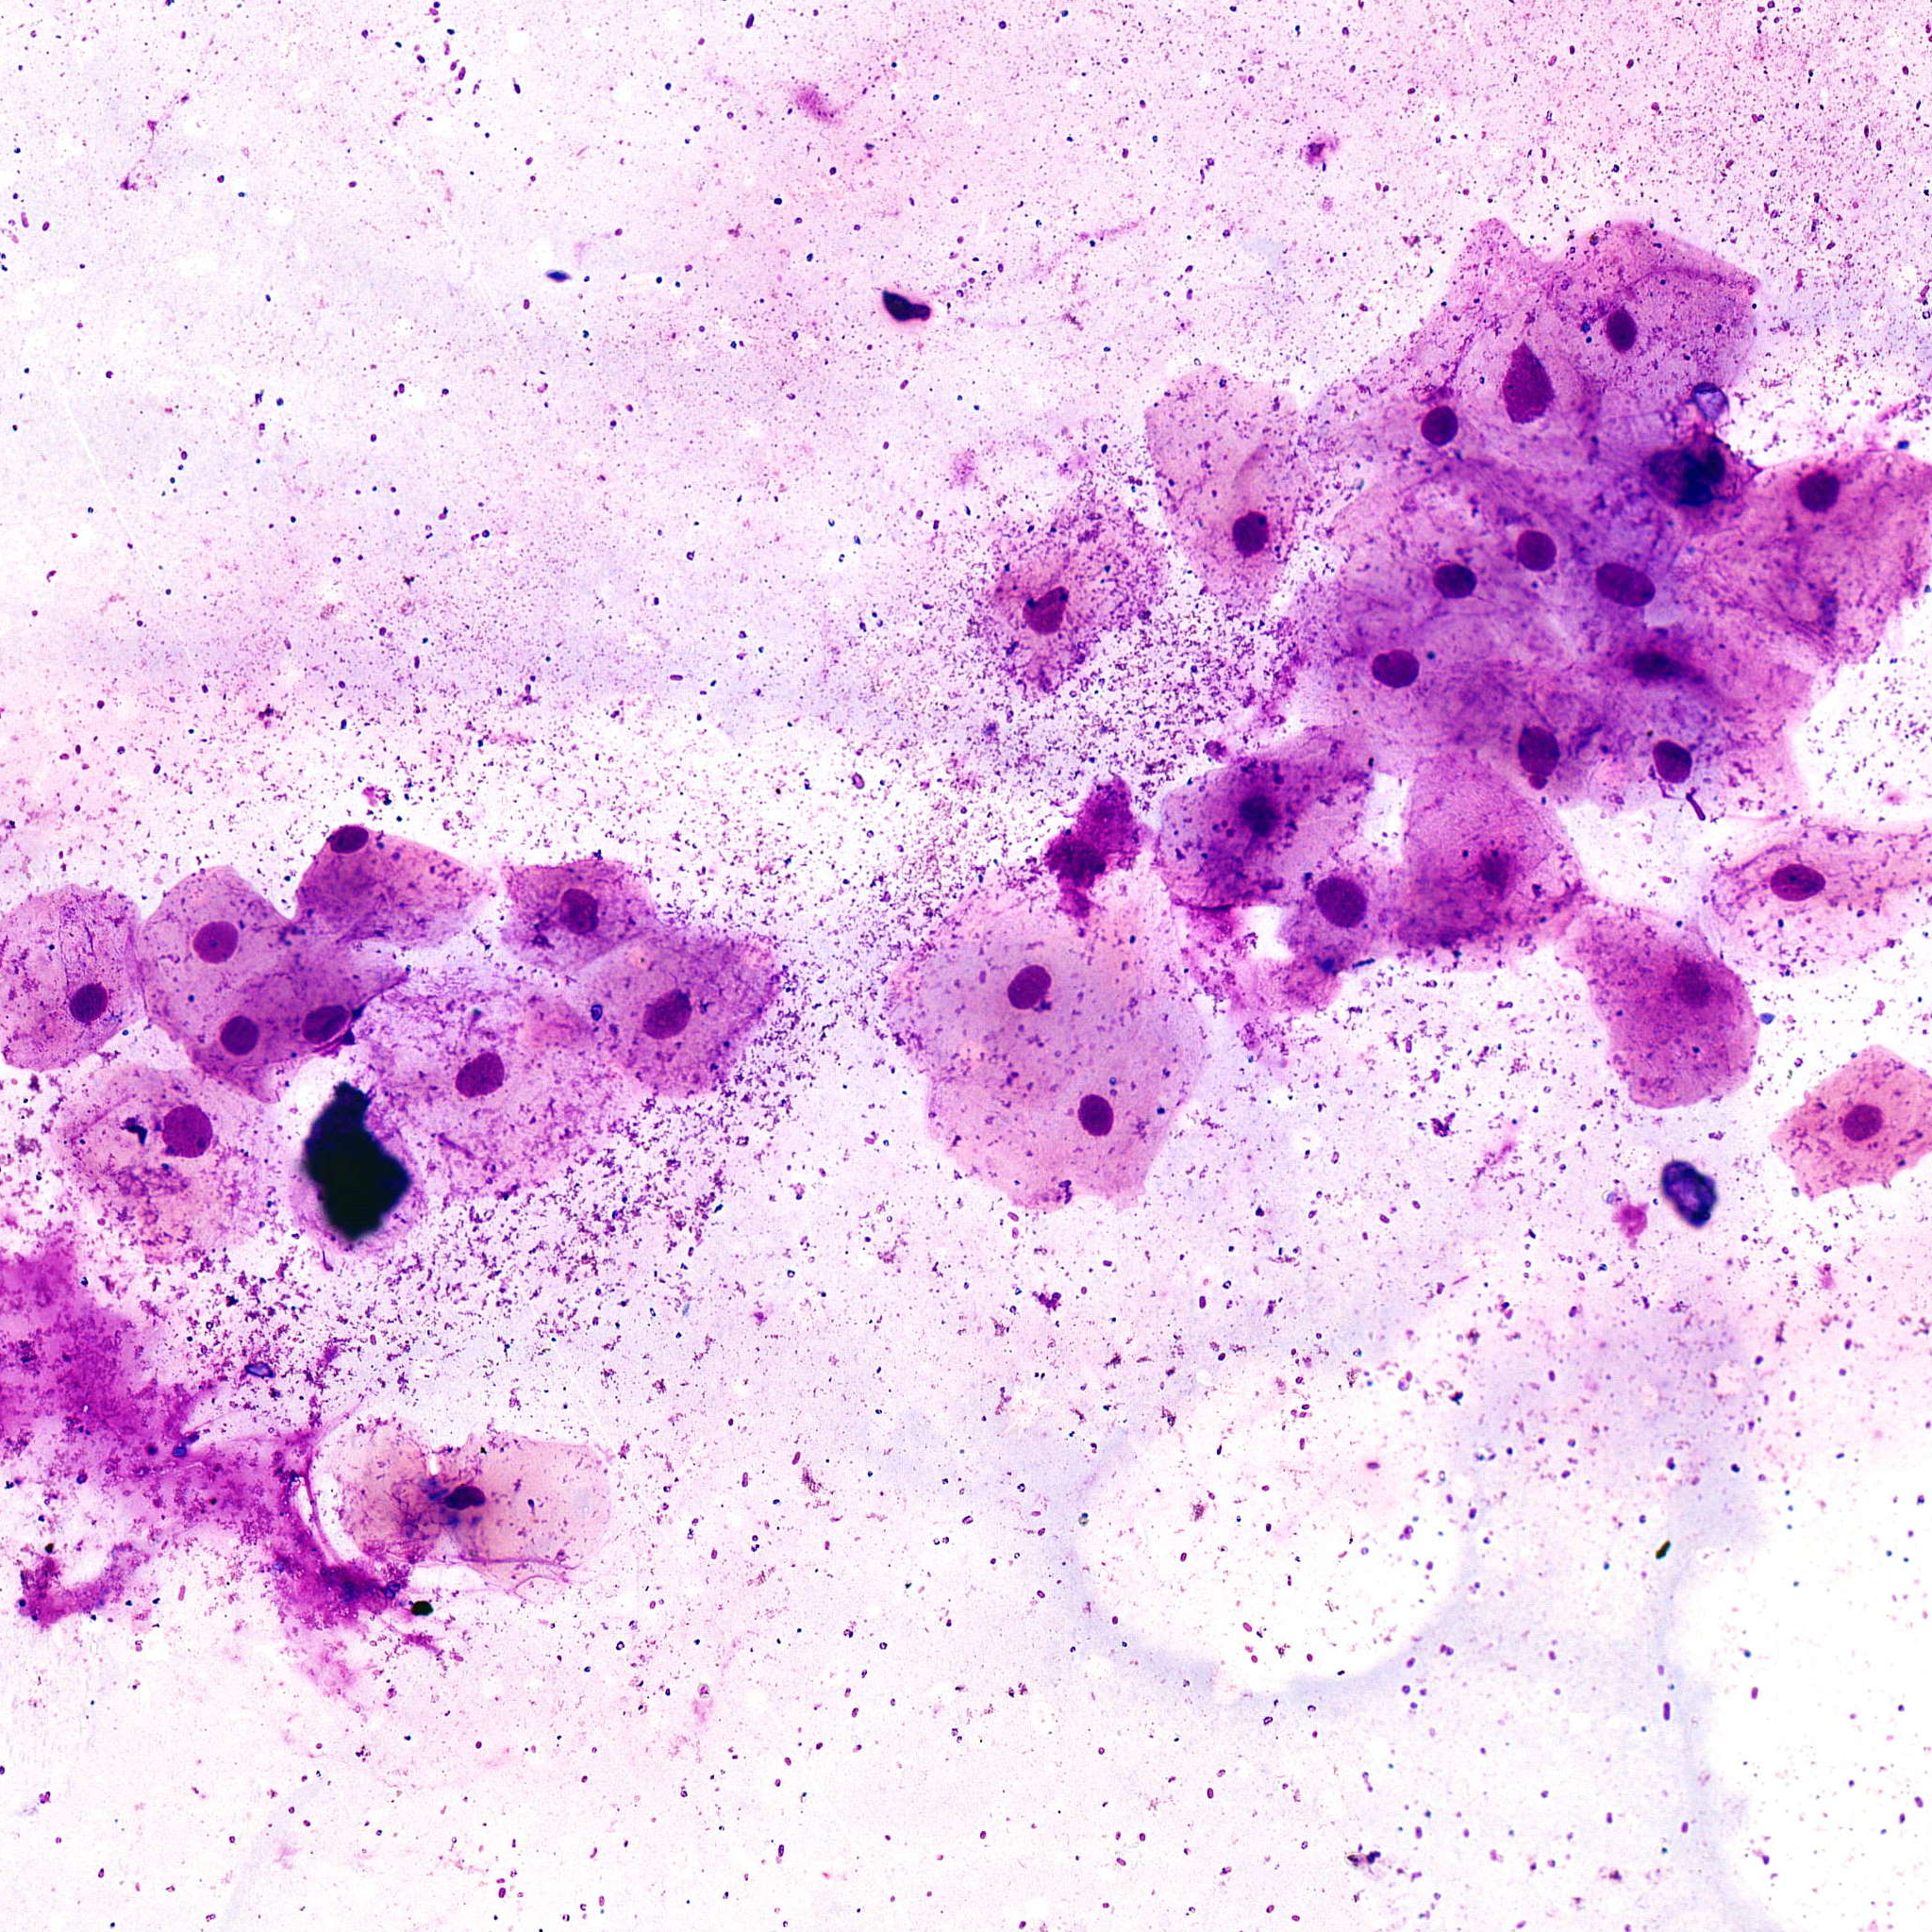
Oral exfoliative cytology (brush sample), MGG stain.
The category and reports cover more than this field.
Sample category I (scale I to IV): benign squamous cells without atypia.
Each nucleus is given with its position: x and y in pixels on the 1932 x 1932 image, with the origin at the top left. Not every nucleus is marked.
Nuclei: x=1621, y=330; x=1528, y=388; x=1439, y=426; x=1818, y=490; x=1250, y=533; x=1535, y=550; x=1454, y=580; x=1624, y=584; x=1050, y=612; x=1394, y=668; x=1539, y=750; x=1672, y=761; x=1258, y=817; x=350, y=839; x=1797, y=882; x=1340, y=901; x=578, y=911; x=215, y=942; x=1691, y=984; x=1029, y=987; x=88, y=1002; x=667, y=1014; x=325, y=1025; x=239, y=1035; x=481, y=1075; x=1095, y=1115; x=1861, y=1122; x=188, y=1131
Original report on the patient: Normal.
Later read of this slide: NILM.